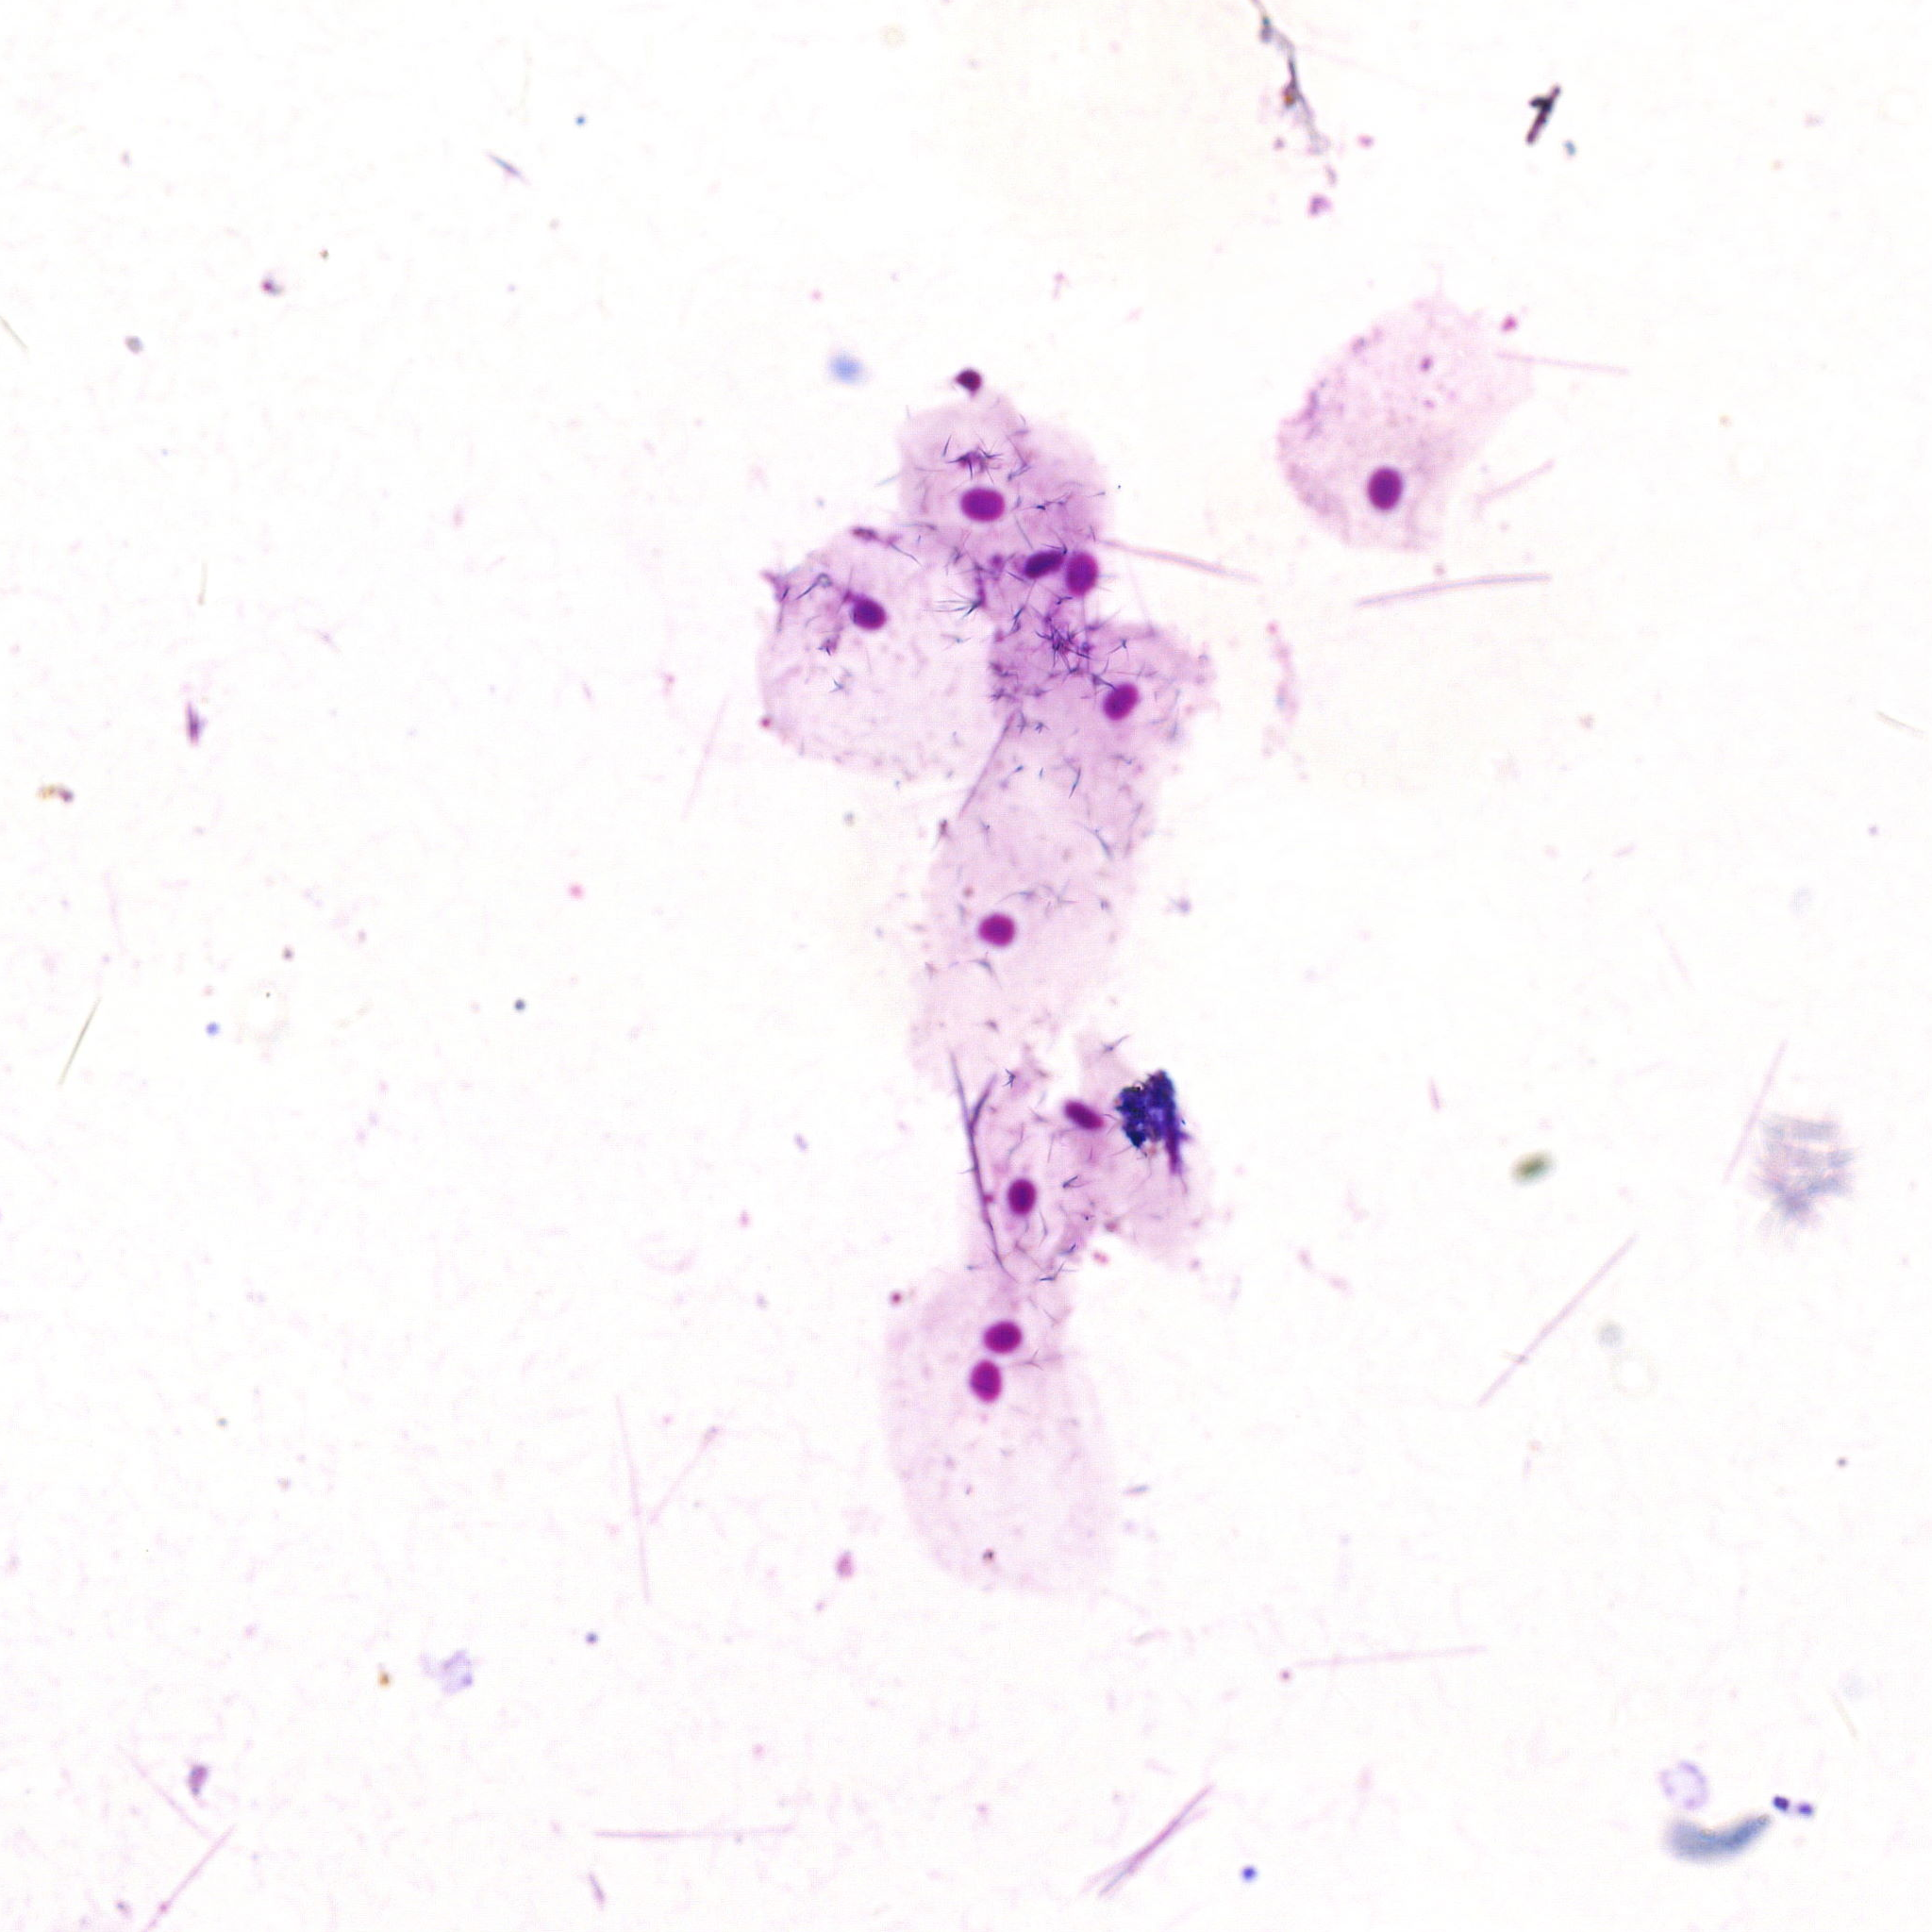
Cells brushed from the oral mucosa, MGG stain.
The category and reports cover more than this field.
Cytological category of the sample: I of IV, normal or benign squamous epithelial cells, no cytological atypia.
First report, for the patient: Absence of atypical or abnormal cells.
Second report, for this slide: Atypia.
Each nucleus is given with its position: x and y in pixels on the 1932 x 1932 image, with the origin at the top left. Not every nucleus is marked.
Nuclei: x=969, y=383; x=1387, y=489; x=983, y=505; x=1044, y=564; x=1083, y=575; x=865, y=611; x=1119, y=702; x=998, y=929; x=1084, y=1115; x=1023, y=1196; x=1002, y=1337; x=985, y=1382